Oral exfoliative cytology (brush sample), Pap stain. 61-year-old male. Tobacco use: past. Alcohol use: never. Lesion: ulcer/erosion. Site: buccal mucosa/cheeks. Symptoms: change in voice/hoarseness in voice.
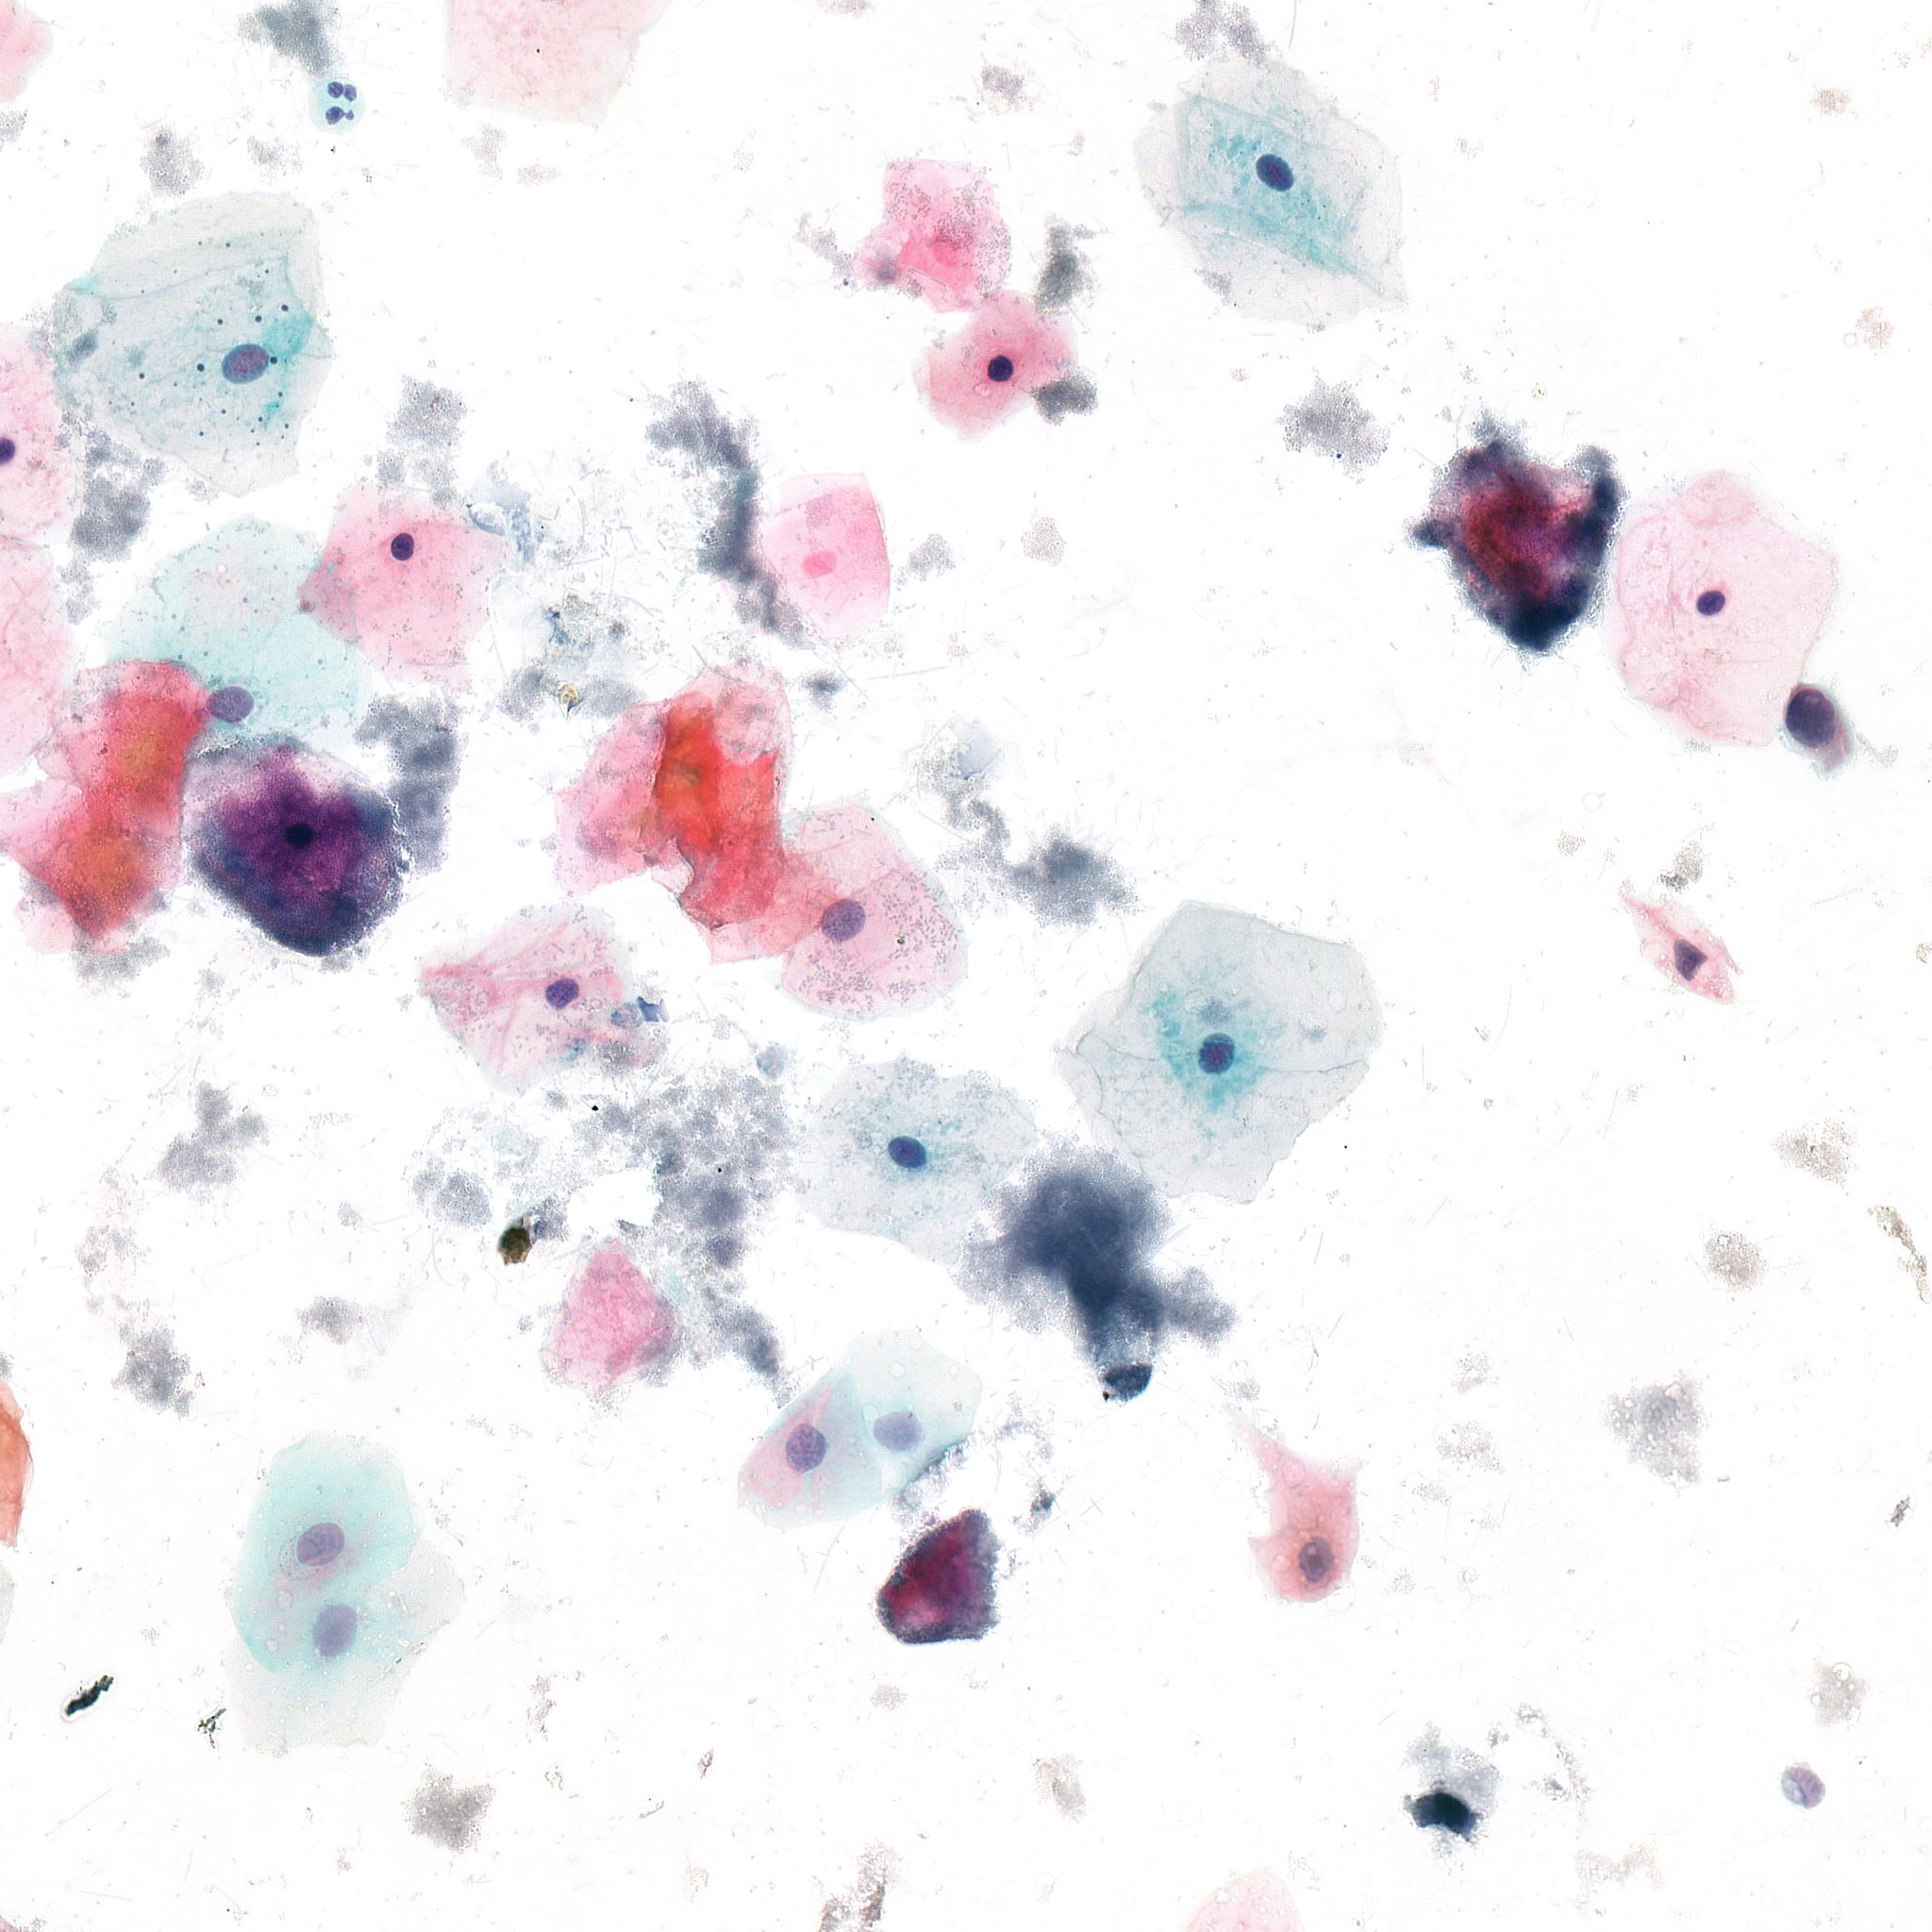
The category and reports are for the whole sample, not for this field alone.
The sample was graded category II or III on a scale from I to IV: changes from mild to suspicious, short of a definite malignant diagnosis.
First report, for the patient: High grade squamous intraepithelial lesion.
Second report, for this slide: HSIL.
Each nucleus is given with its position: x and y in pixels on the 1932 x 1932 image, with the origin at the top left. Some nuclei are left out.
Nuclei: x=1274, y=173; x=247, y=365; x=1000, y=368; x=403, y=547; x=819, y=565; x=1711, y=603; x=230, y=704; x=298, y=836; x=843, y=921; x=563, y=994; x=1216, y=1054; x=908, y=1152; x=898, y=1430; x=806, y=1448; x=321, y=1545; x=1316, y=1560; x=336, y=1631